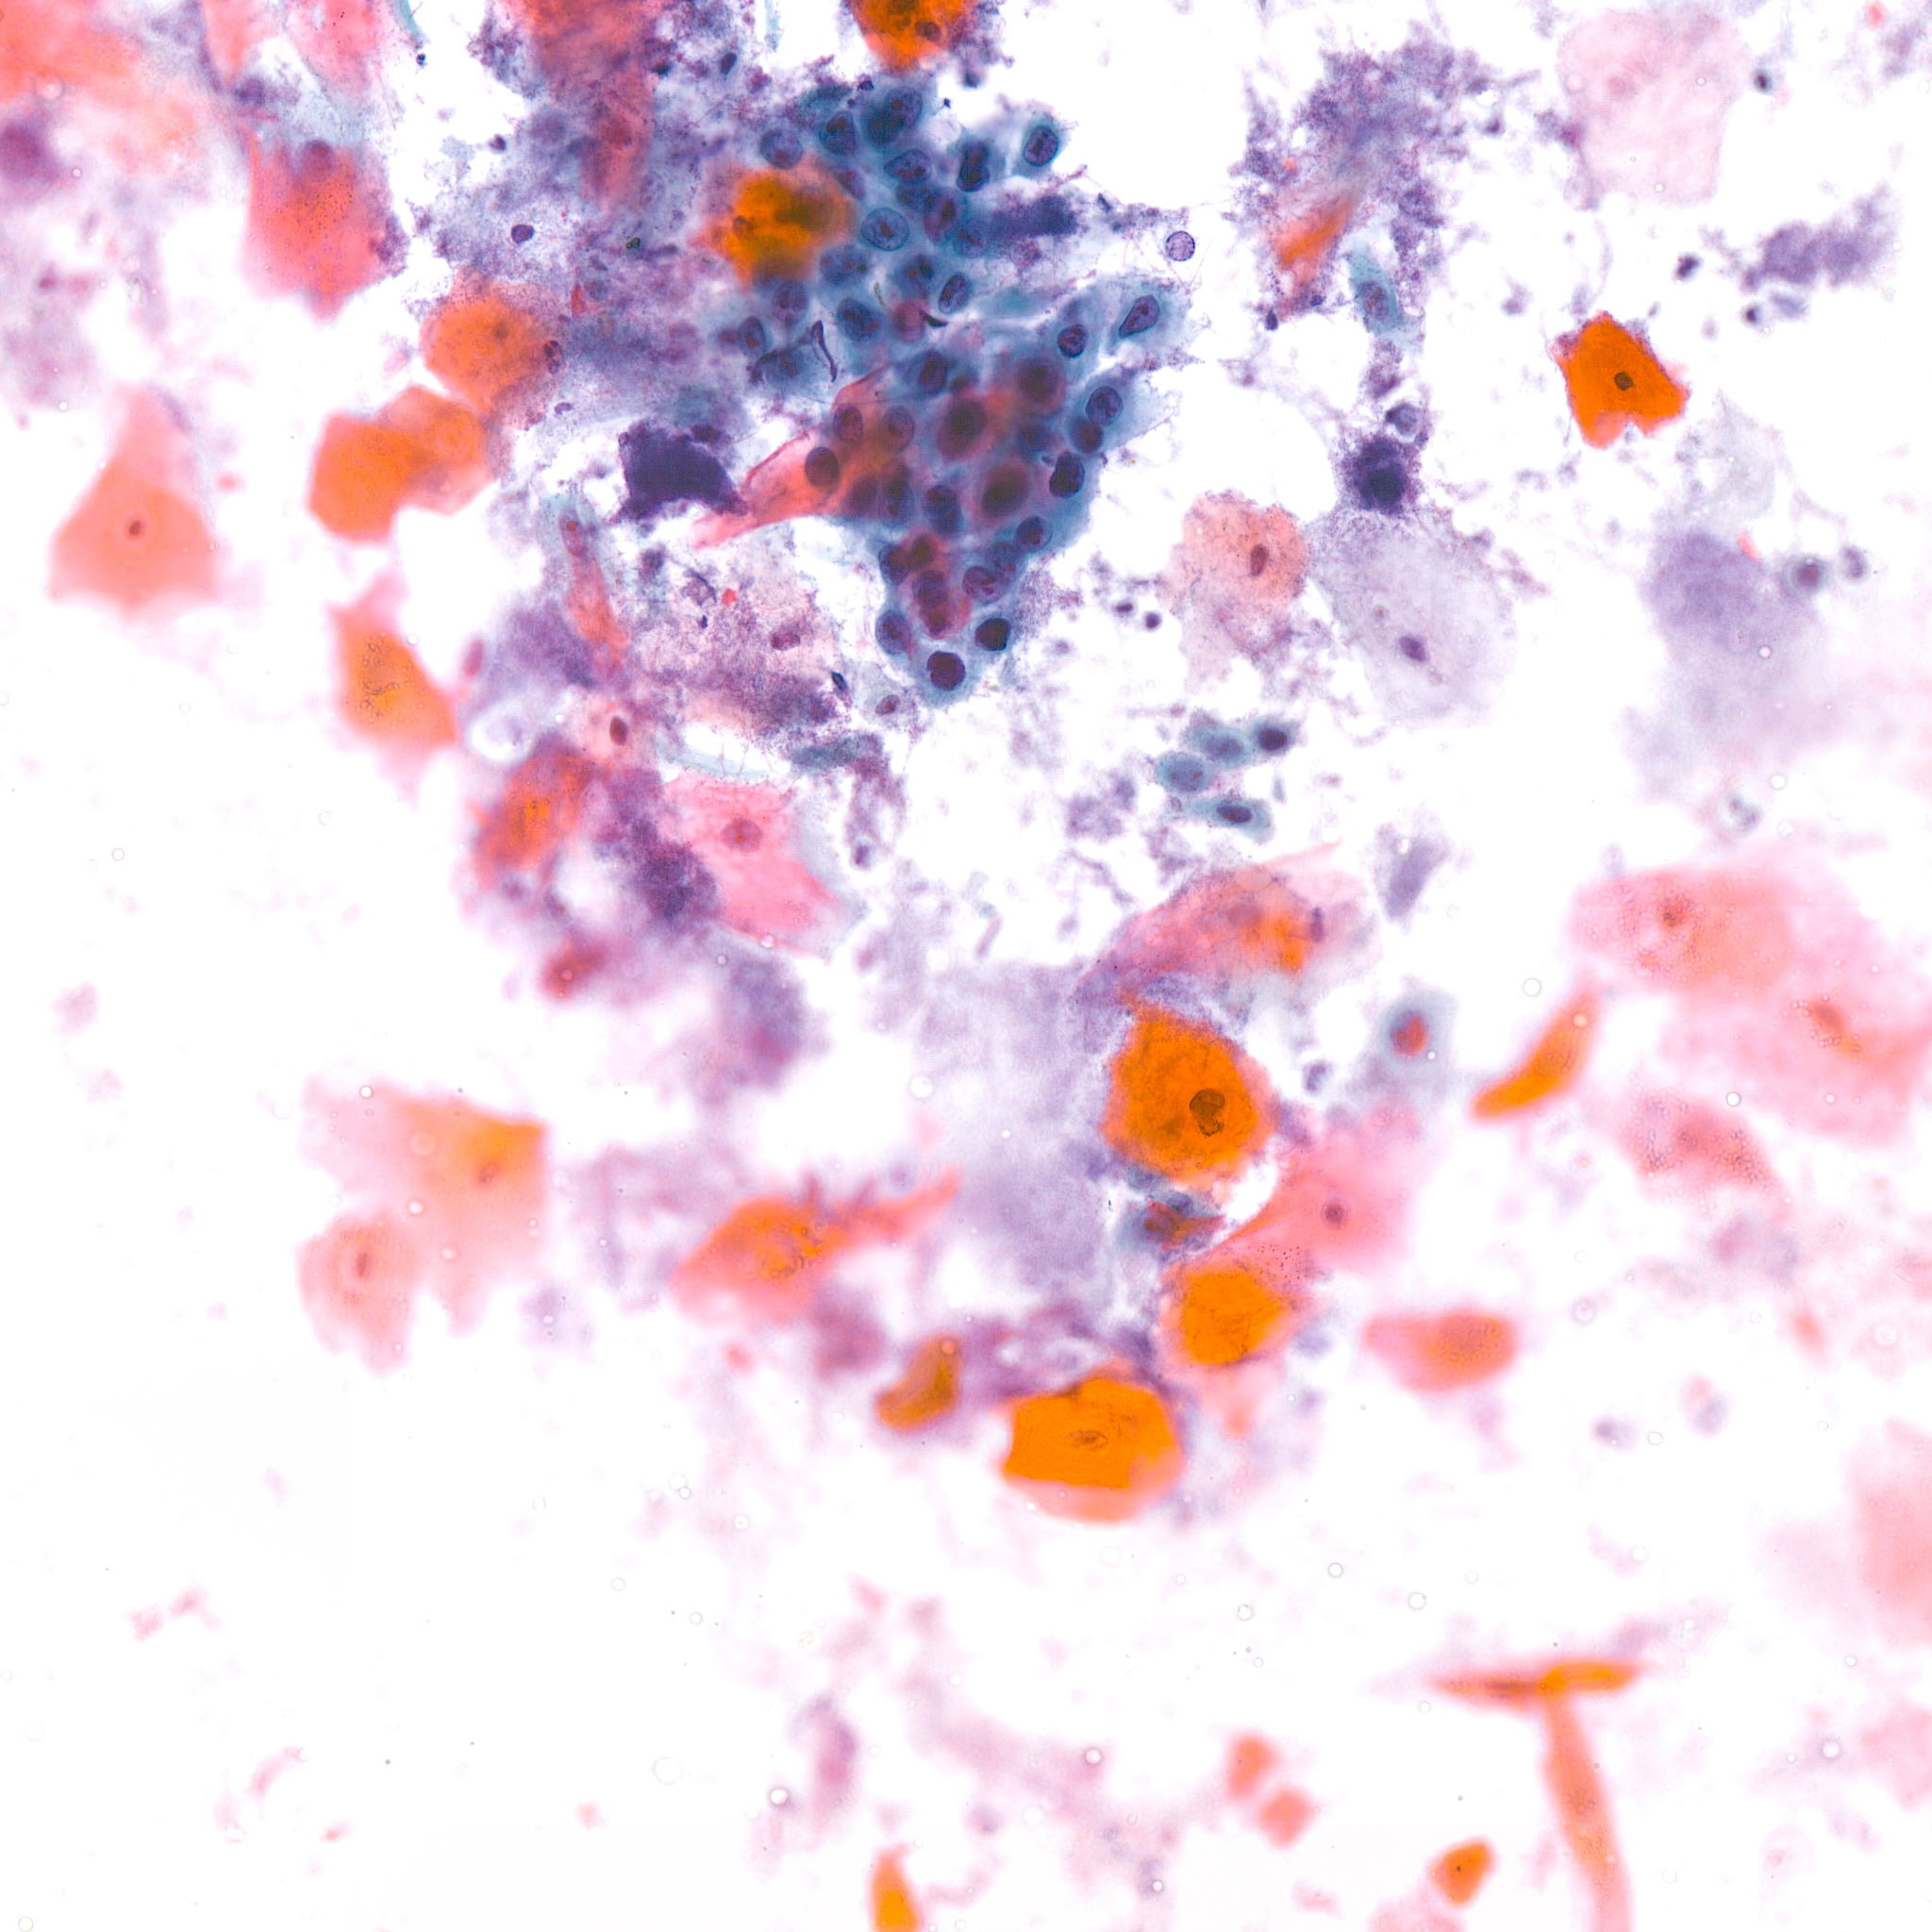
Oral brush cytology, Papanicolaou stain.
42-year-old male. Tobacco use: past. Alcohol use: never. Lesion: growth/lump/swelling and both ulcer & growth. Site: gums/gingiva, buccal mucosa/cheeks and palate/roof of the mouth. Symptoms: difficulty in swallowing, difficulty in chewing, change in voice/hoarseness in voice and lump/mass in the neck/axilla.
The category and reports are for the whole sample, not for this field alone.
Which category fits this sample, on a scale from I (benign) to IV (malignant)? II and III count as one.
Category II or III: changes from mild to suspicious, short of a definite malignant diagnosis.
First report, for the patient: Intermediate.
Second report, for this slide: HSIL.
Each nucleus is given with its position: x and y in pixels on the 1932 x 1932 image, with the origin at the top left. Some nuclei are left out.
Nuclei: x=902, y=107; x=883, y=127; x=838, y=134; x=1041, y=146; x=781, y=148; x=908, y=165; x=973, y=167; x=850, y=184; x=945, y=217; x=885, y=228; x=843, y=266; x=954, y=293; x=790, y=303; x=1139, y=316; x=855, y=320; x=750, y=337; x=1072, y=340; x=778, y=366; x=932, y=373; x=1040, y=379; x=1623, y=381; x=1104, y=405; x=848, y=424; x=964, y=430; x=899, y=431; x=1088, y=435; x=822, y=469; x=1066, y=475; x=1007, y=493; x=860, y=496; x=897, y=505; x=943, y=511; x=1031, y=533; x=1007, y=560; x=895, y=566; x=984, y=585; x=891, y=632; x=992, y=634; x=945, y=671; x=1274, y=738; x=1222, y=747; x=1183, y=776; x=1234, y=813; x=1207, y=1112